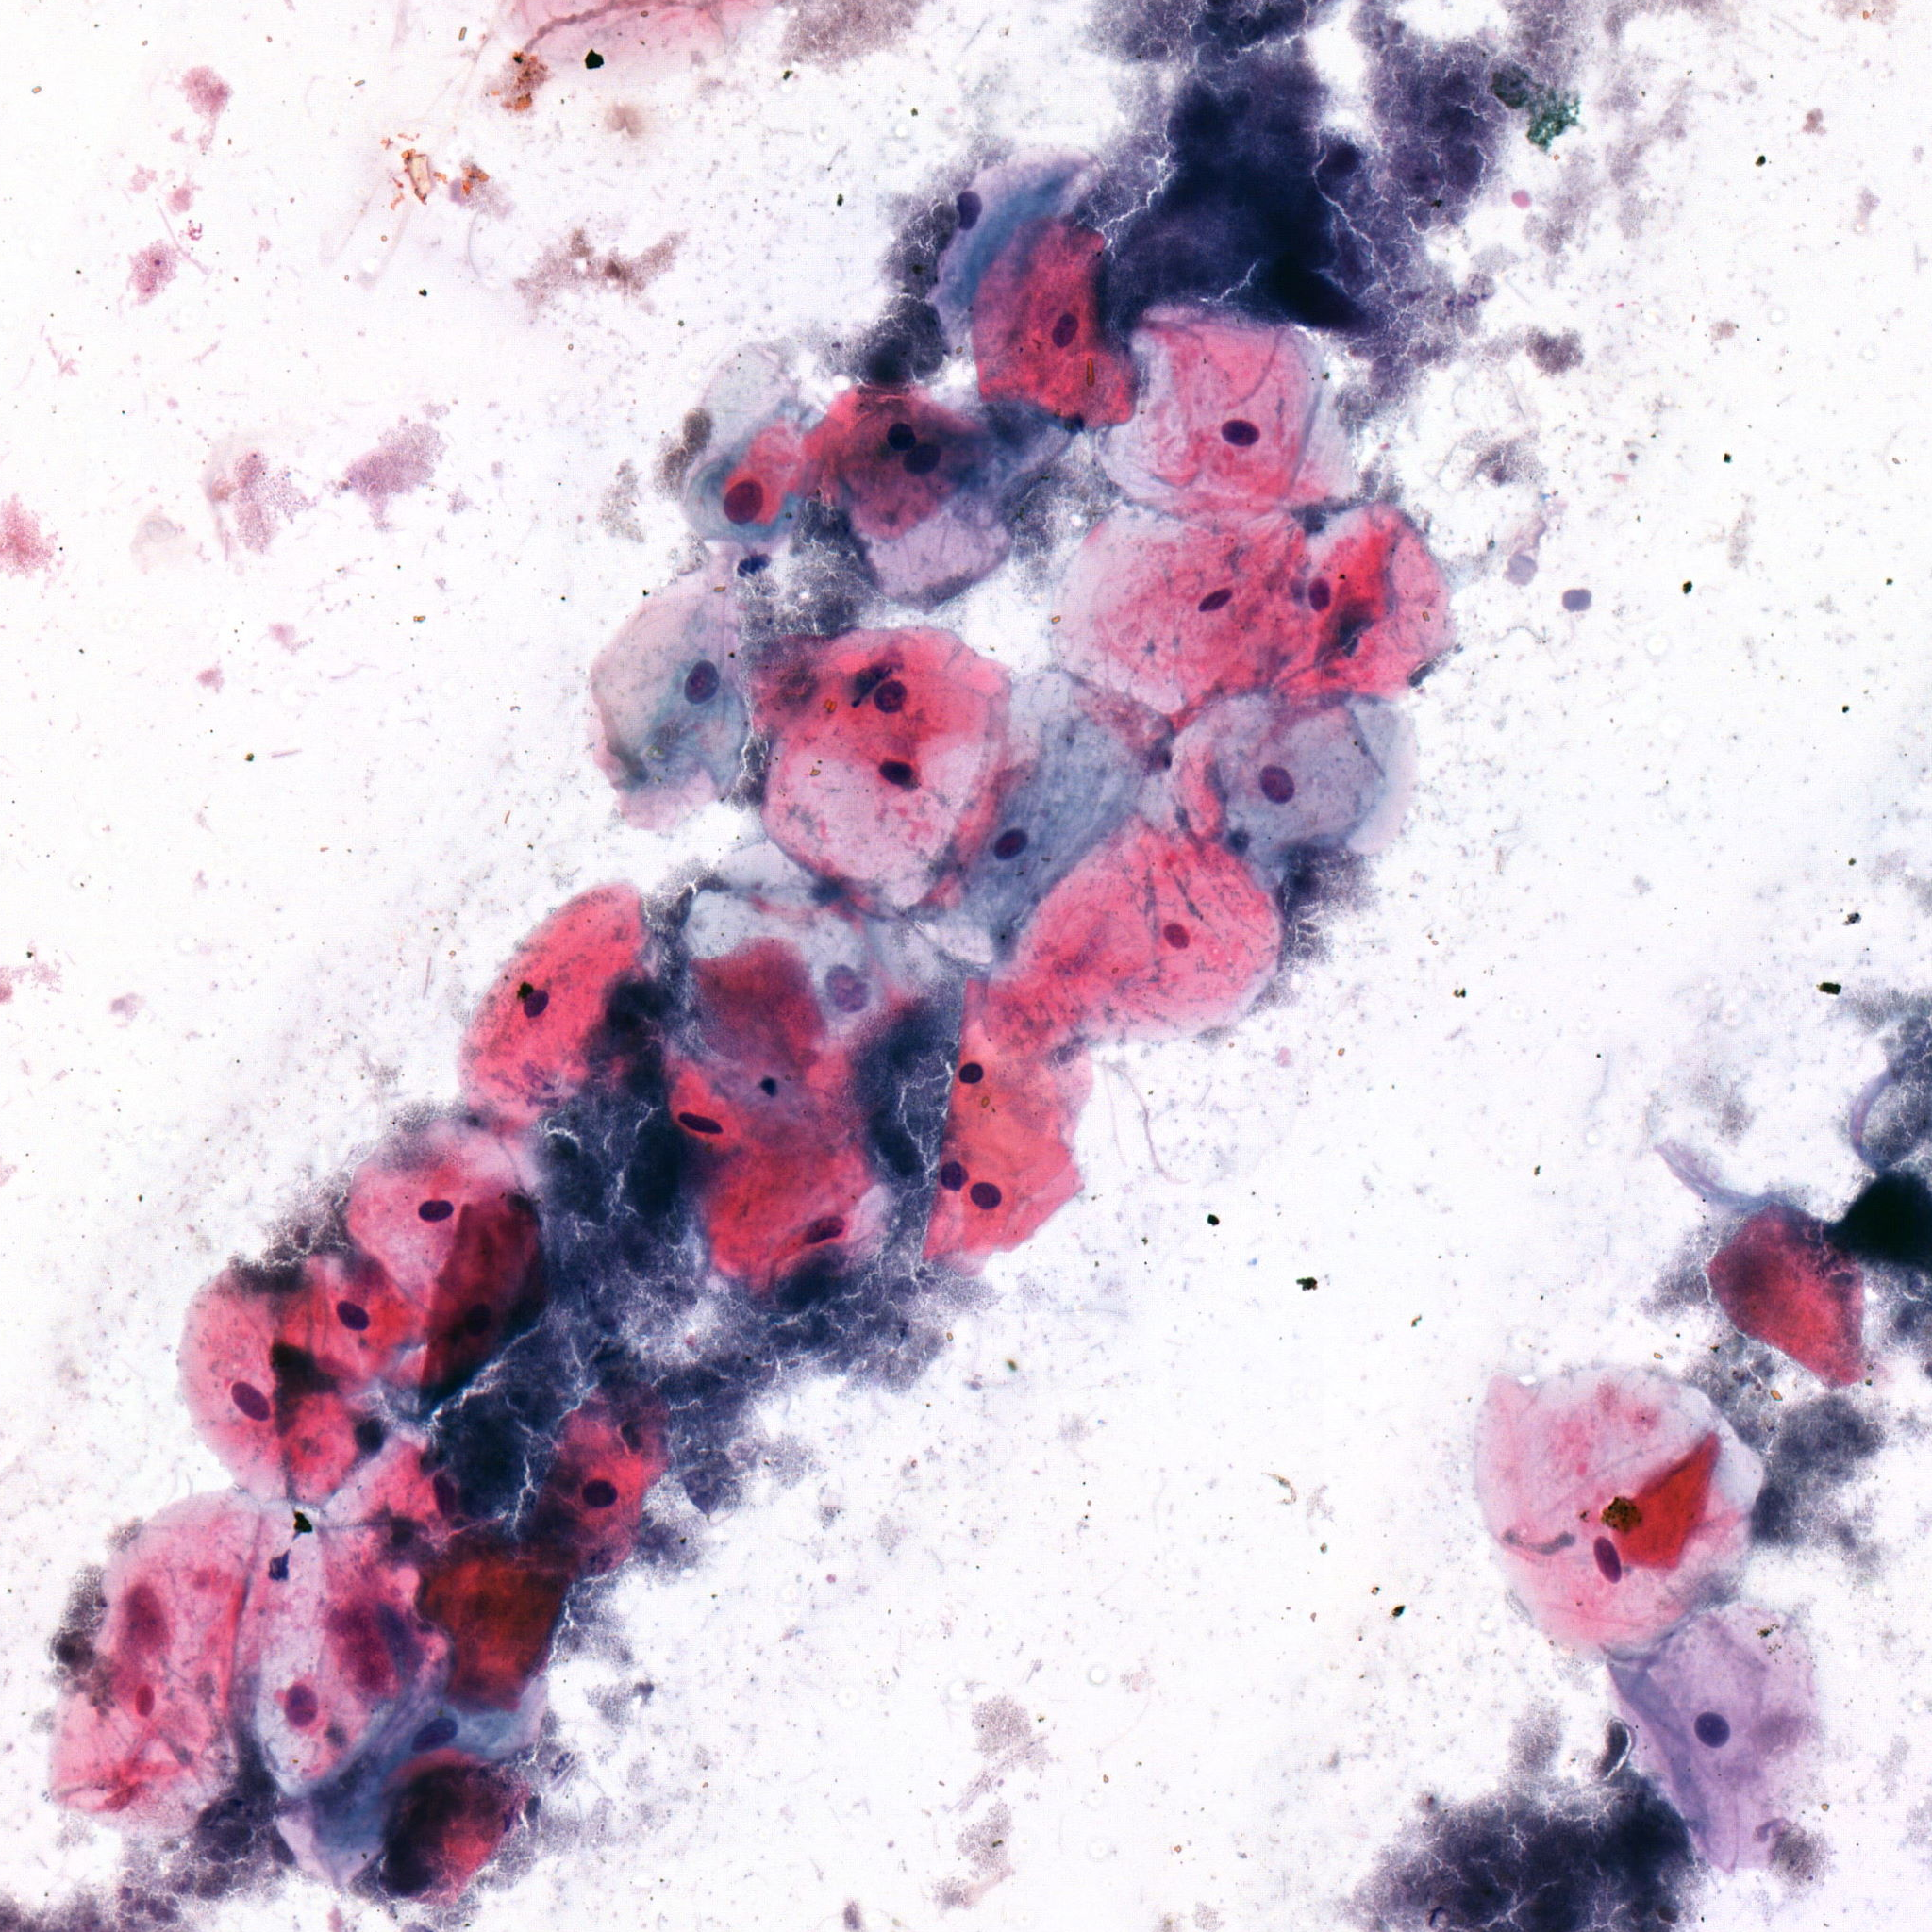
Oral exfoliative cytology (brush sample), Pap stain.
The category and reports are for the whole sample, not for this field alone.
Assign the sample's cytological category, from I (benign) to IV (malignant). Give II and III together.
Category I: normal or benign squamous epithelial cells, no cytological atypia.
First report, for the patient: Normal.
Second report, for this slide: Normal.
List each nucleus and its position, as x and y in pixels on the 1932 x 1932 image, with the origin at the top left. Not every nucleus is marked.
Nuclei: x=1066, y=330; x=1241, y=433; x=901, y=437; x=922, y=459; x=744, y=502; x=1320, y=594; x=1215, y=600; x=702, y=681; x=890, y=698; x=899, y=775; x=1277, y=784; x=1012, y=845; x=1177, y=935; x=849, y=990; x=537, y=1004; x=971, y=1074; x=768, y=1087; x=954, y=1176; x=986, y=1196; x=437, y=1210; x=825, y=1230; x=353, y=1315; x=477, y=1320; x=250, y=1400; x=600, y=1493; x=1607, y=1559; x=145, y=1701; x=301, y=1705; x=1712, y=1730; x=436, y=1735